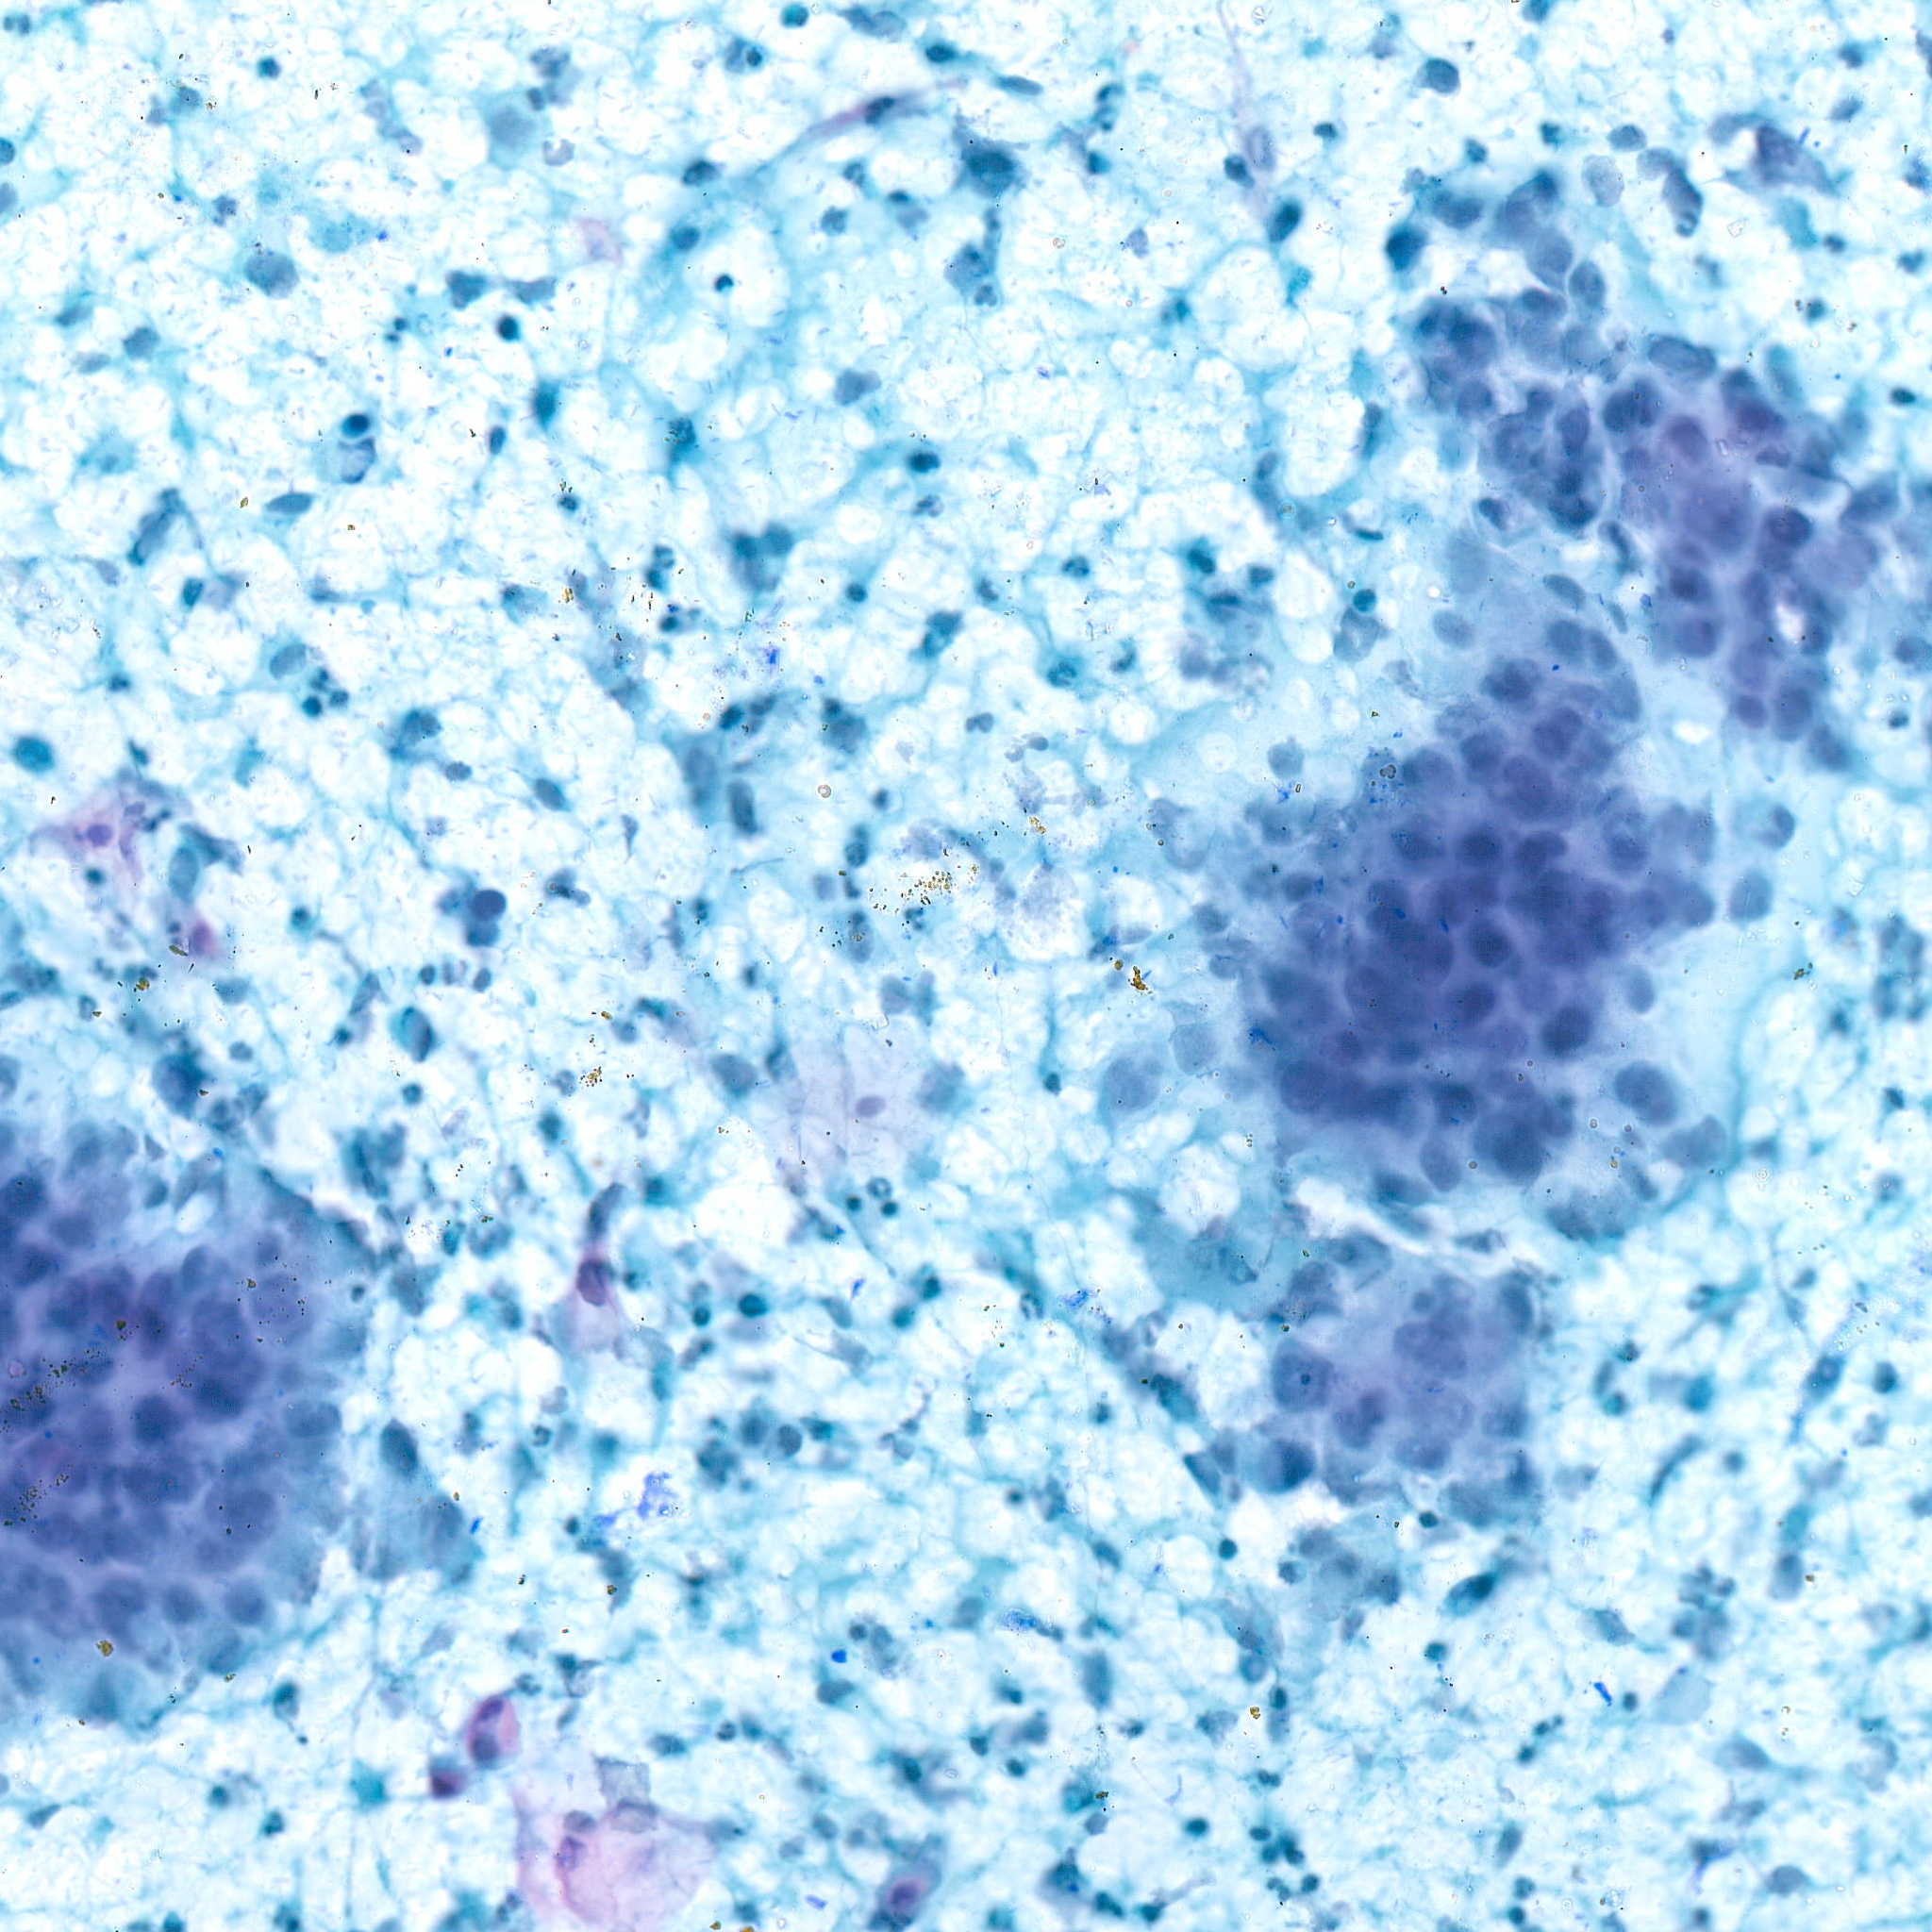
Brush smear from the mouth, Pap stain.
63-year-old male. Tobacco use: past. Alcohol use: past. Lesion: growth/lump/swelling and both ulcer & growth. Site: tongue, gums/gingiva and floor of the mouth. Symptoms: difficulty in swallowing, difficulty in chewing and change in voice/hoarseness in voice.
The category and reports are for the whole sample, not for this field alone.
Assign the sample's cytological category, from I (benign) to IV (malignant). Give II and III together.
Category IV: malignant cells with marked atypia.
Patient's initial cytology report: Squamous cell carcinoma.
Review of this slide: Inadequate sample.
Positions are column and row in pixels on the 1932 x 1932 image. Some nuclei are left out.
Nuclei: column 1676, row 359; column 1572, row 421; column 1692, row 441; column 1787, row 527; column 1687, row 586; column 1695, row 639; column 1751, row 709; column 1560, row 730; column 1530, row 788; column 1483, row 849; column 1541, row 855; column 1490, row 944; column 1433, row 960; column 1475, row 1006; column 1566, row 1032; column 1304, row 1087; column 1649, row 1093; column 1456, row 1105; column 1444, row 1166; column 23, row 1199; column 74, row 1232; column 33, row 1266; column 70, row 1303; column 157, row 1314; column 220, row 1332; column 1429, row 1351; column 1302, row 1376; column 216, row 1398; column 313, row 1418; column 1362, row 1418; column 154, row 1419; column 97, row 1429; column 55, row 1466; column 160, row 1478; column 253, row 1517; column 56, row 1530; column 181, row 1604; column 243, row 1605